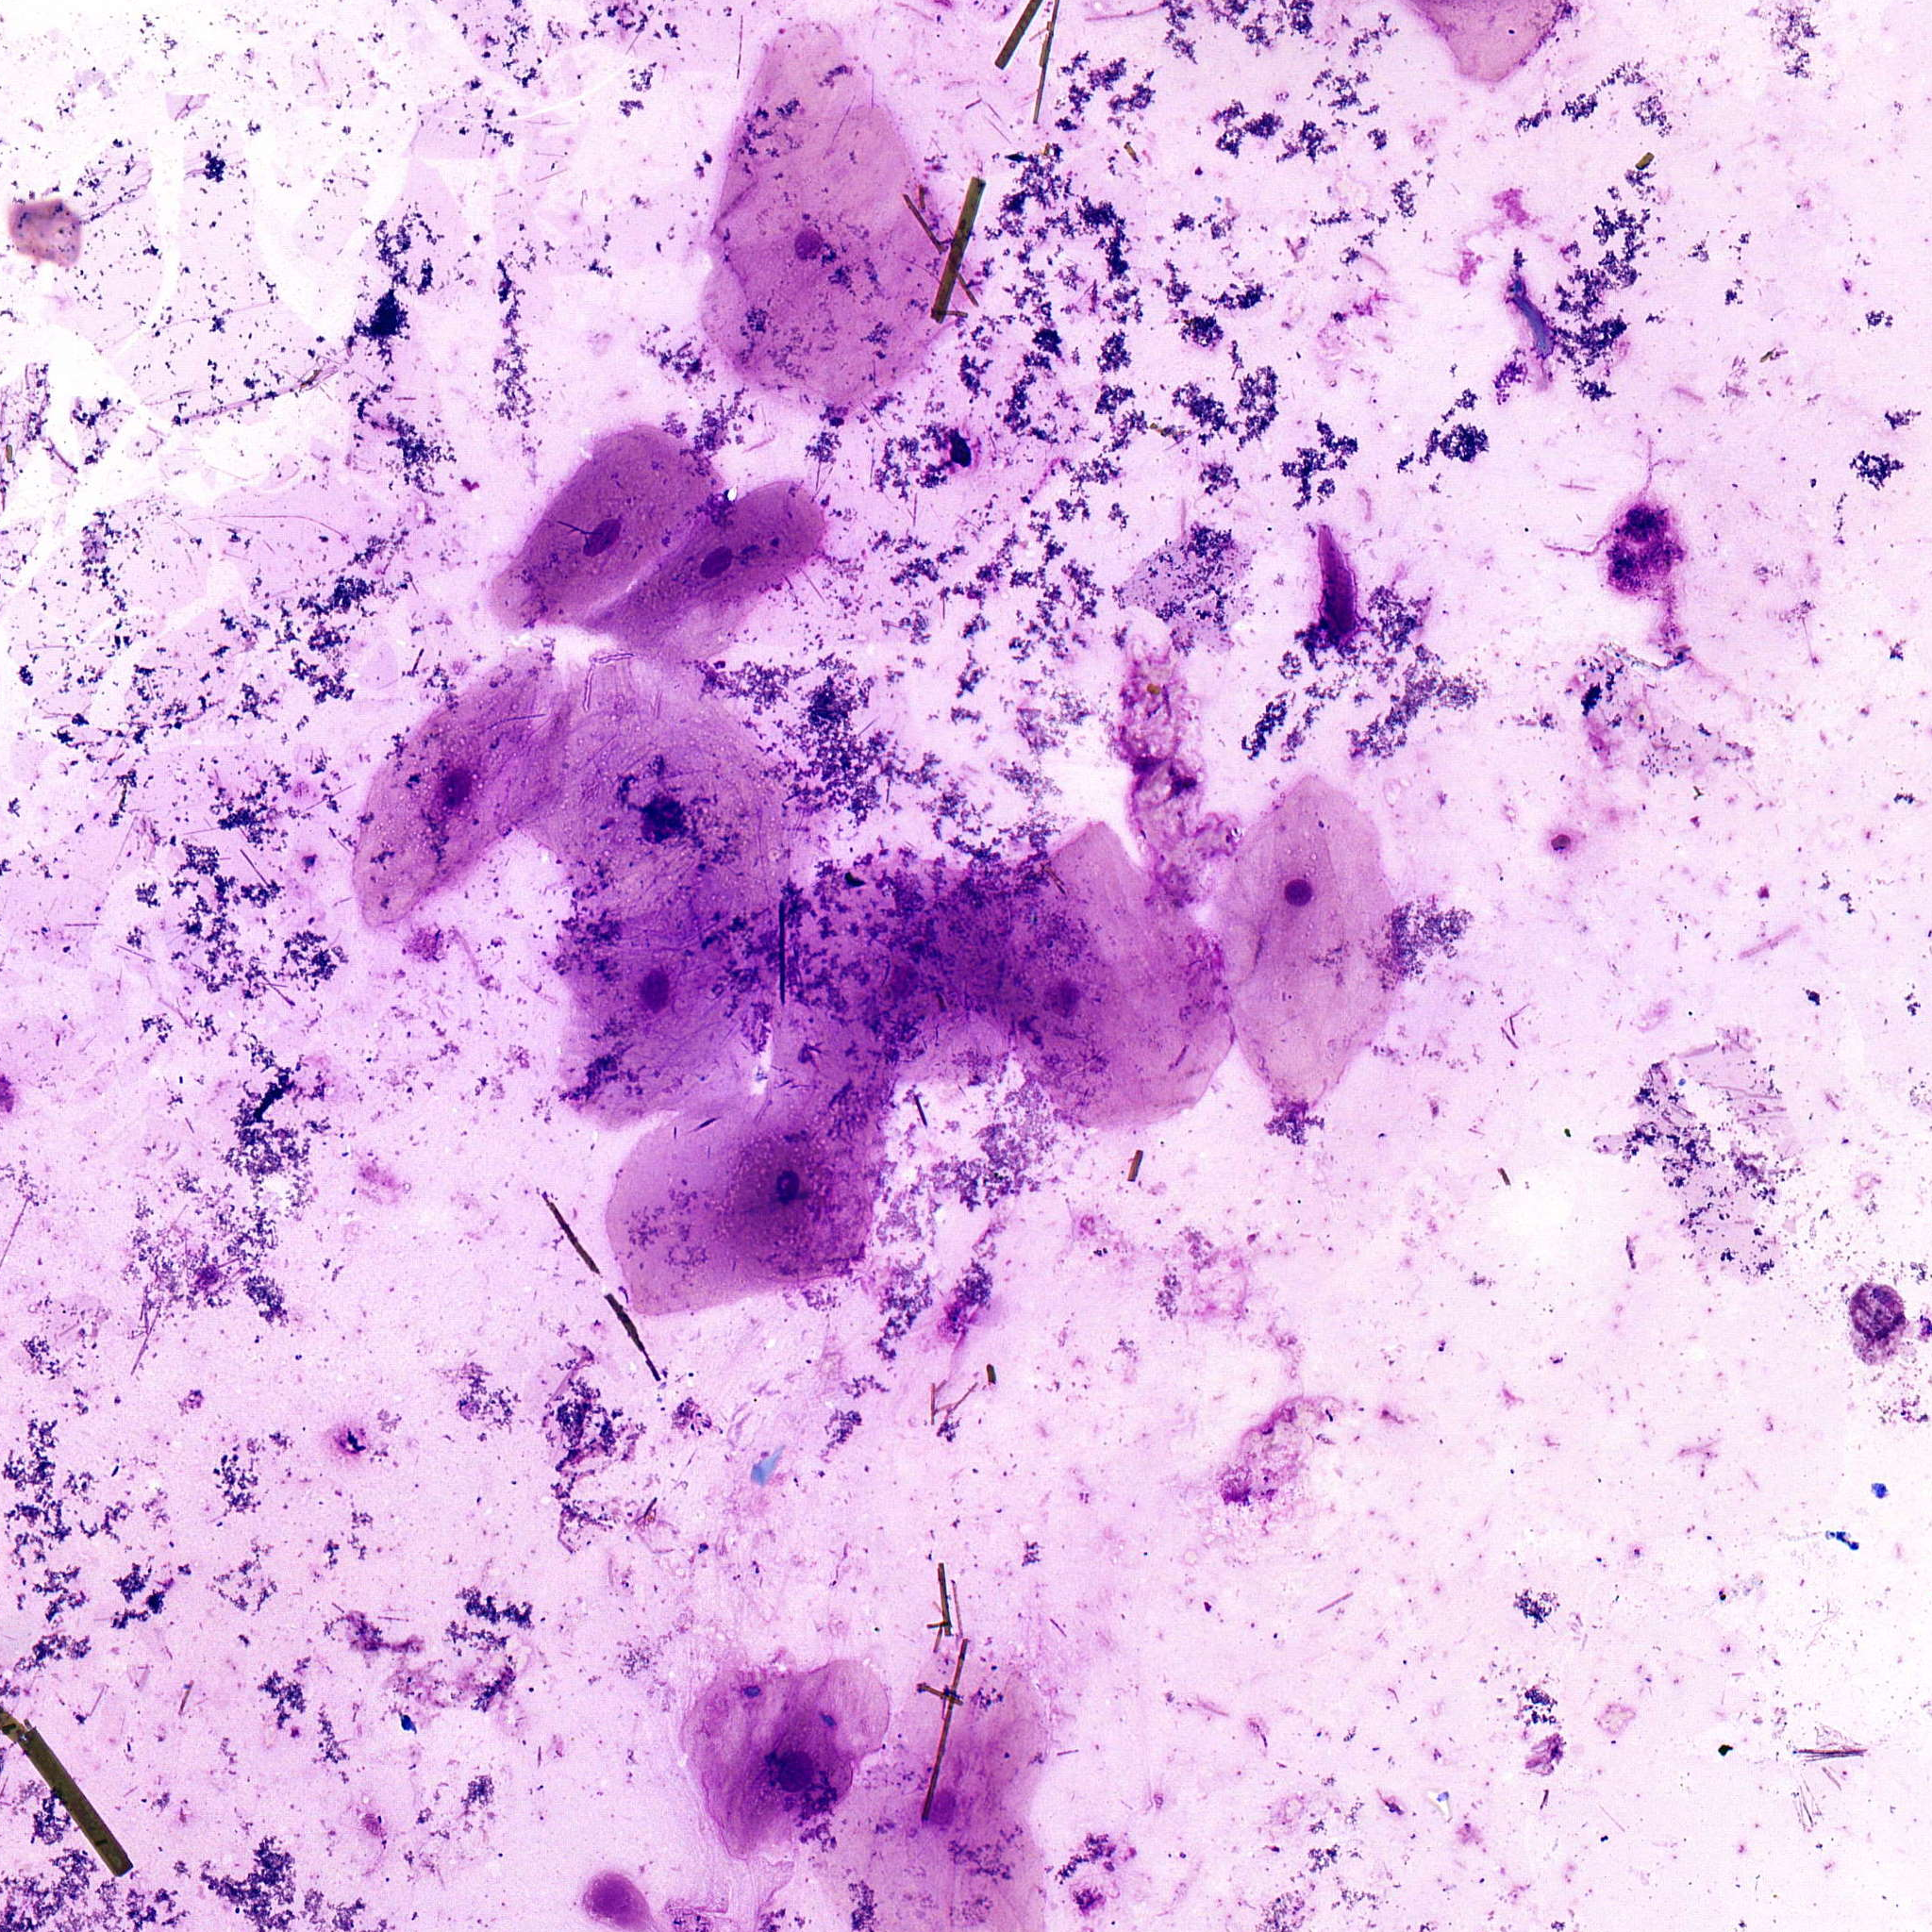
Oral brush cytology, MGG stain.
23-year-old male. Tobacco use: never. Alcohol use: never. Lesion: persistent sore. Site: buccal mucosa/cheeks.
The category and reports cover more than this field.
Sample category I (scale I to IV): benign squamous cells without atypia.
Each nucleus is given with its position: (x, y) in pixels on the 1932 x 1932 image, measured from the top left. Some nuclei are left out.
Nuclei: (808, 244); (601, 537); (717, 562); (455, 790); (662, 819); (1298, 892); (904, 982); (652, 991); (1066, 999); (788, 1186); (795, 1771); (941, 1808)
First report, for the patient: Normal.
Second report, for this slide: NILM.